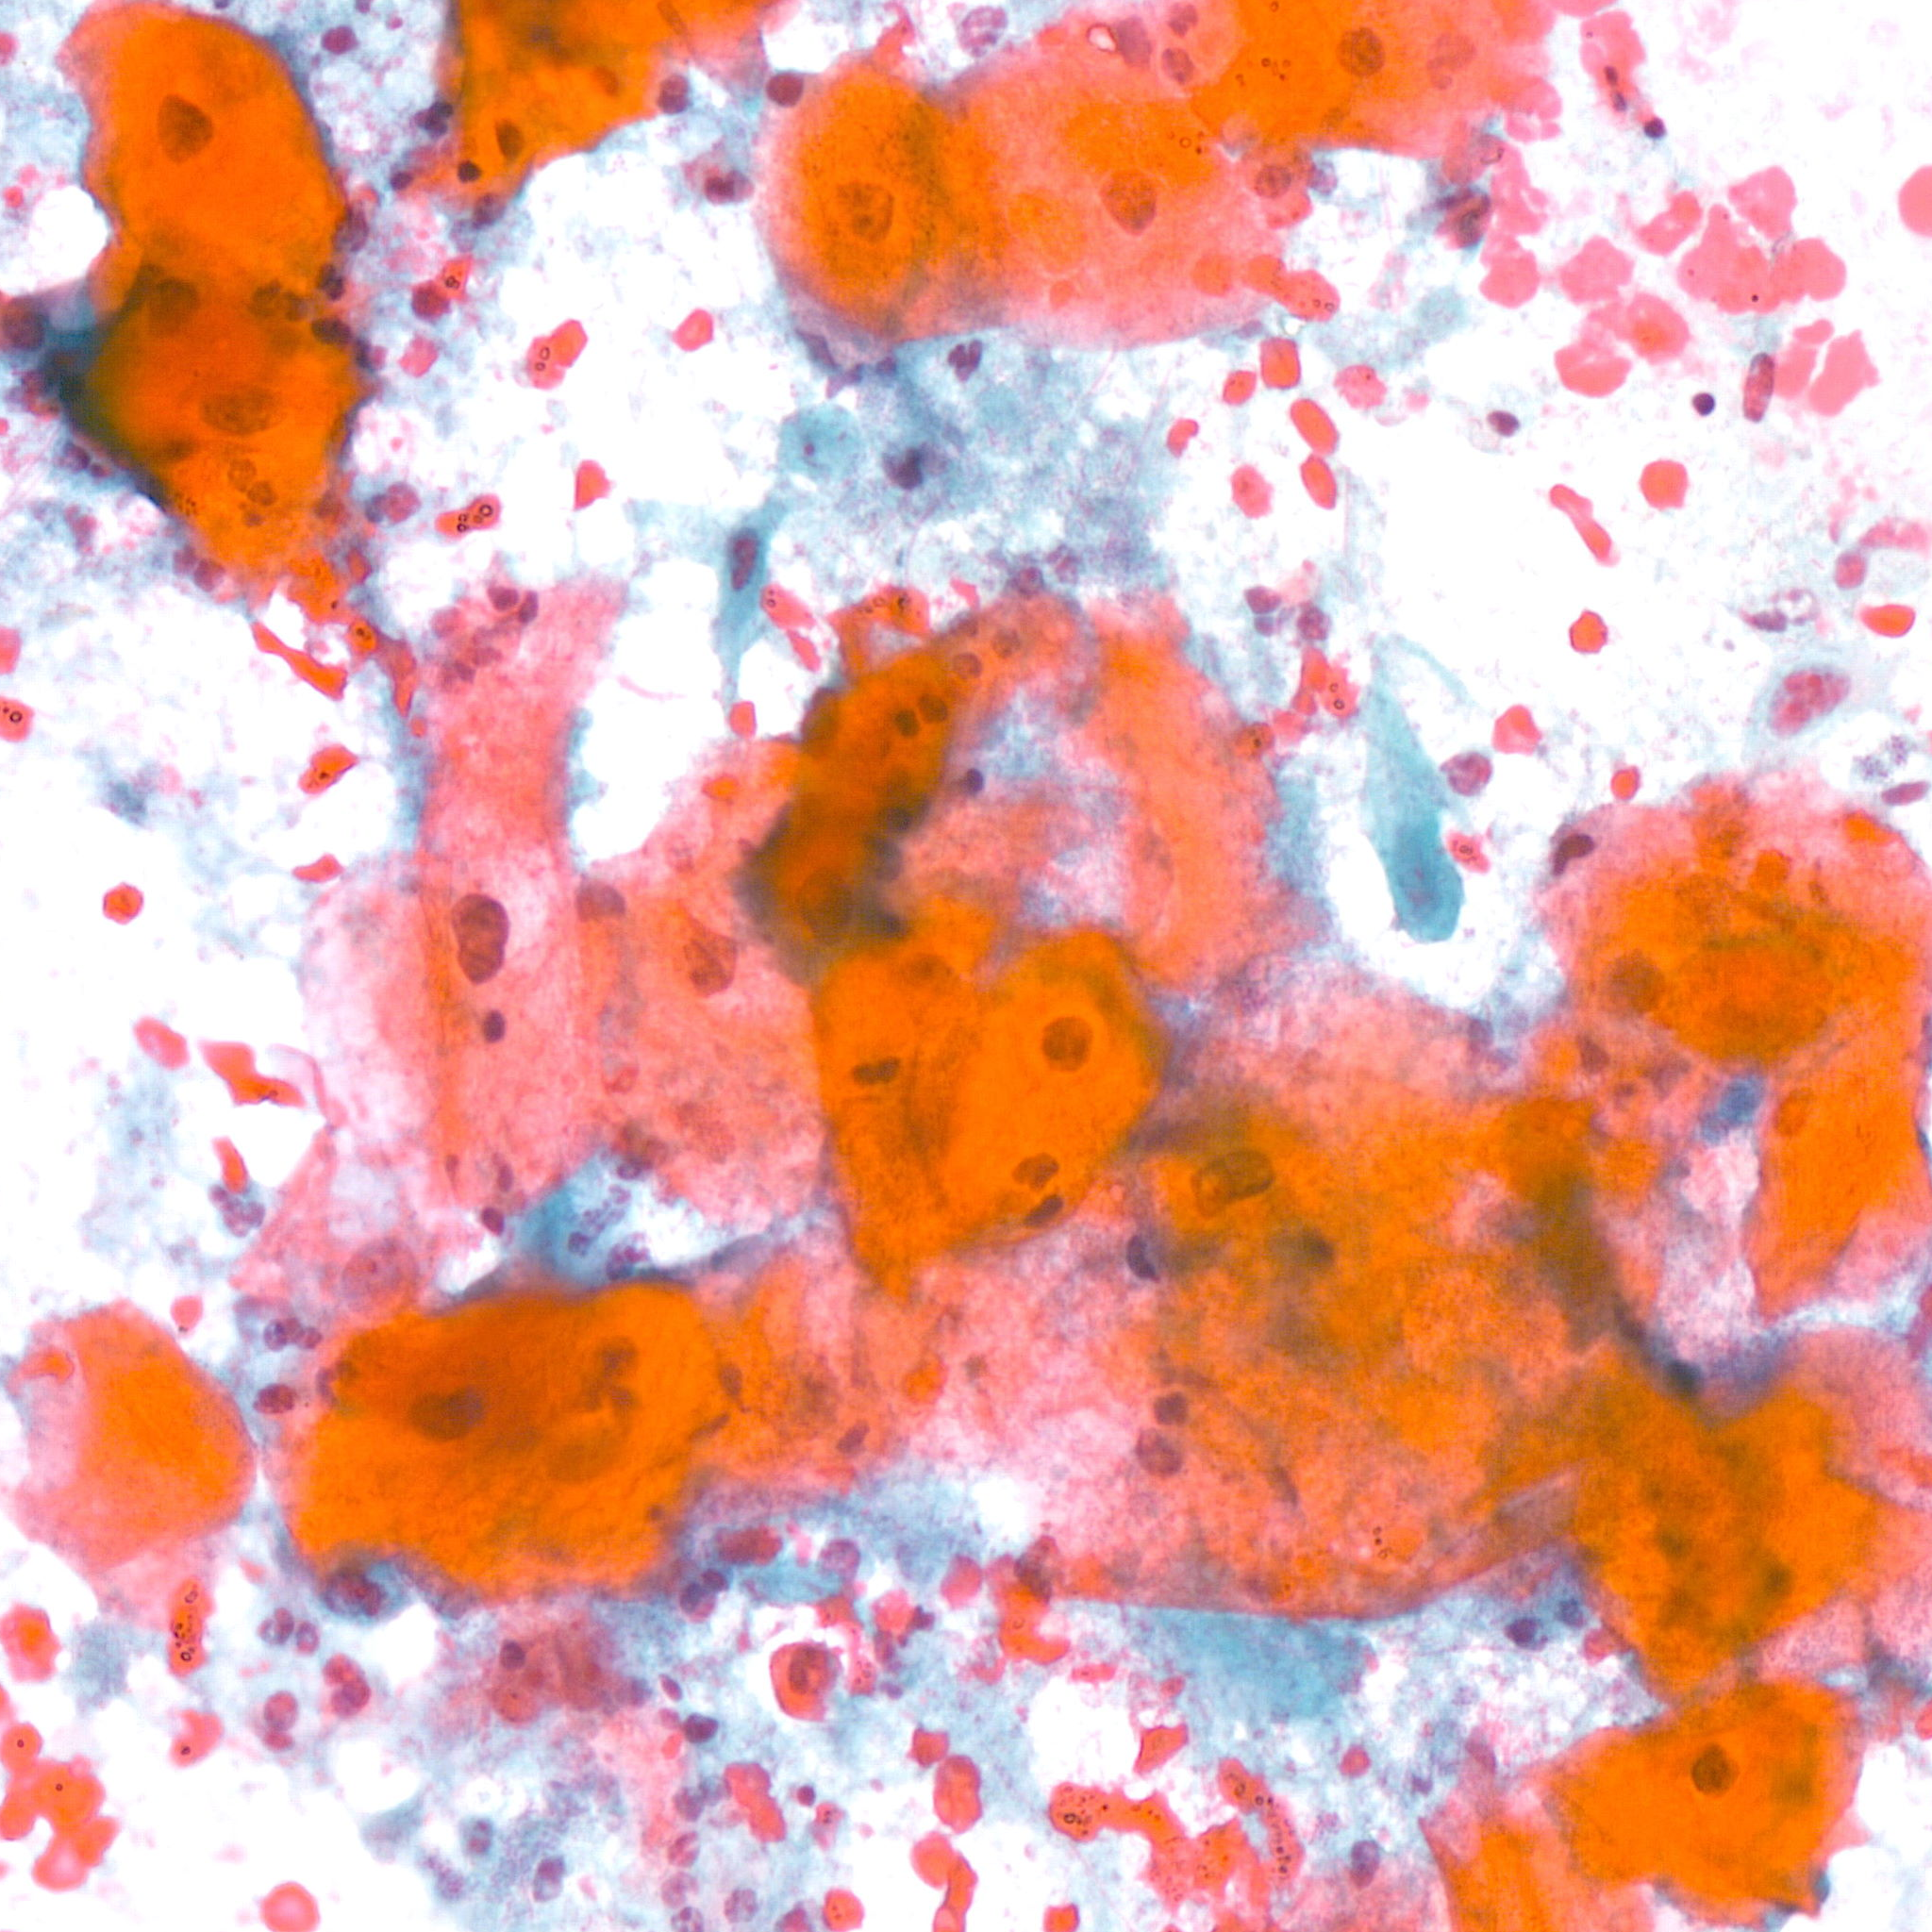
Brush smear from the mouth, Papanicolaou stain.
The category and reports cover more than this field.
Cytological category of the sample: IV of IV, malignant cells with marked atypia.
Patient's initial cytology report: Squamous cell carcinoma.
Review of this slide: Malignant and atypia cells are seen; SCC.
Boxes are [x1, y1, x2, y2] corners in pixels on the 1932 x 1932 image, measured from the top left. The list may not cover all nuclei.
Nuclei: [1335, 28, 1385, 76]; [159, 96, 216, 164]; [1102, 171, 1154, 233]; [837, 182, 895, 244]; [201, 383, 286, 433]; [452, 892, 508, 983]; [1602, 958, 1664, 1012]; [1041, 1019, 1089, 1071]; [1192, 1154, 1271, 1216]; [342, 1241, 416, 1322]; [406, 1389, 489, 1439]; [1135, 1431, 1182, 1476]; [1690, 1744, 1736, 1793]